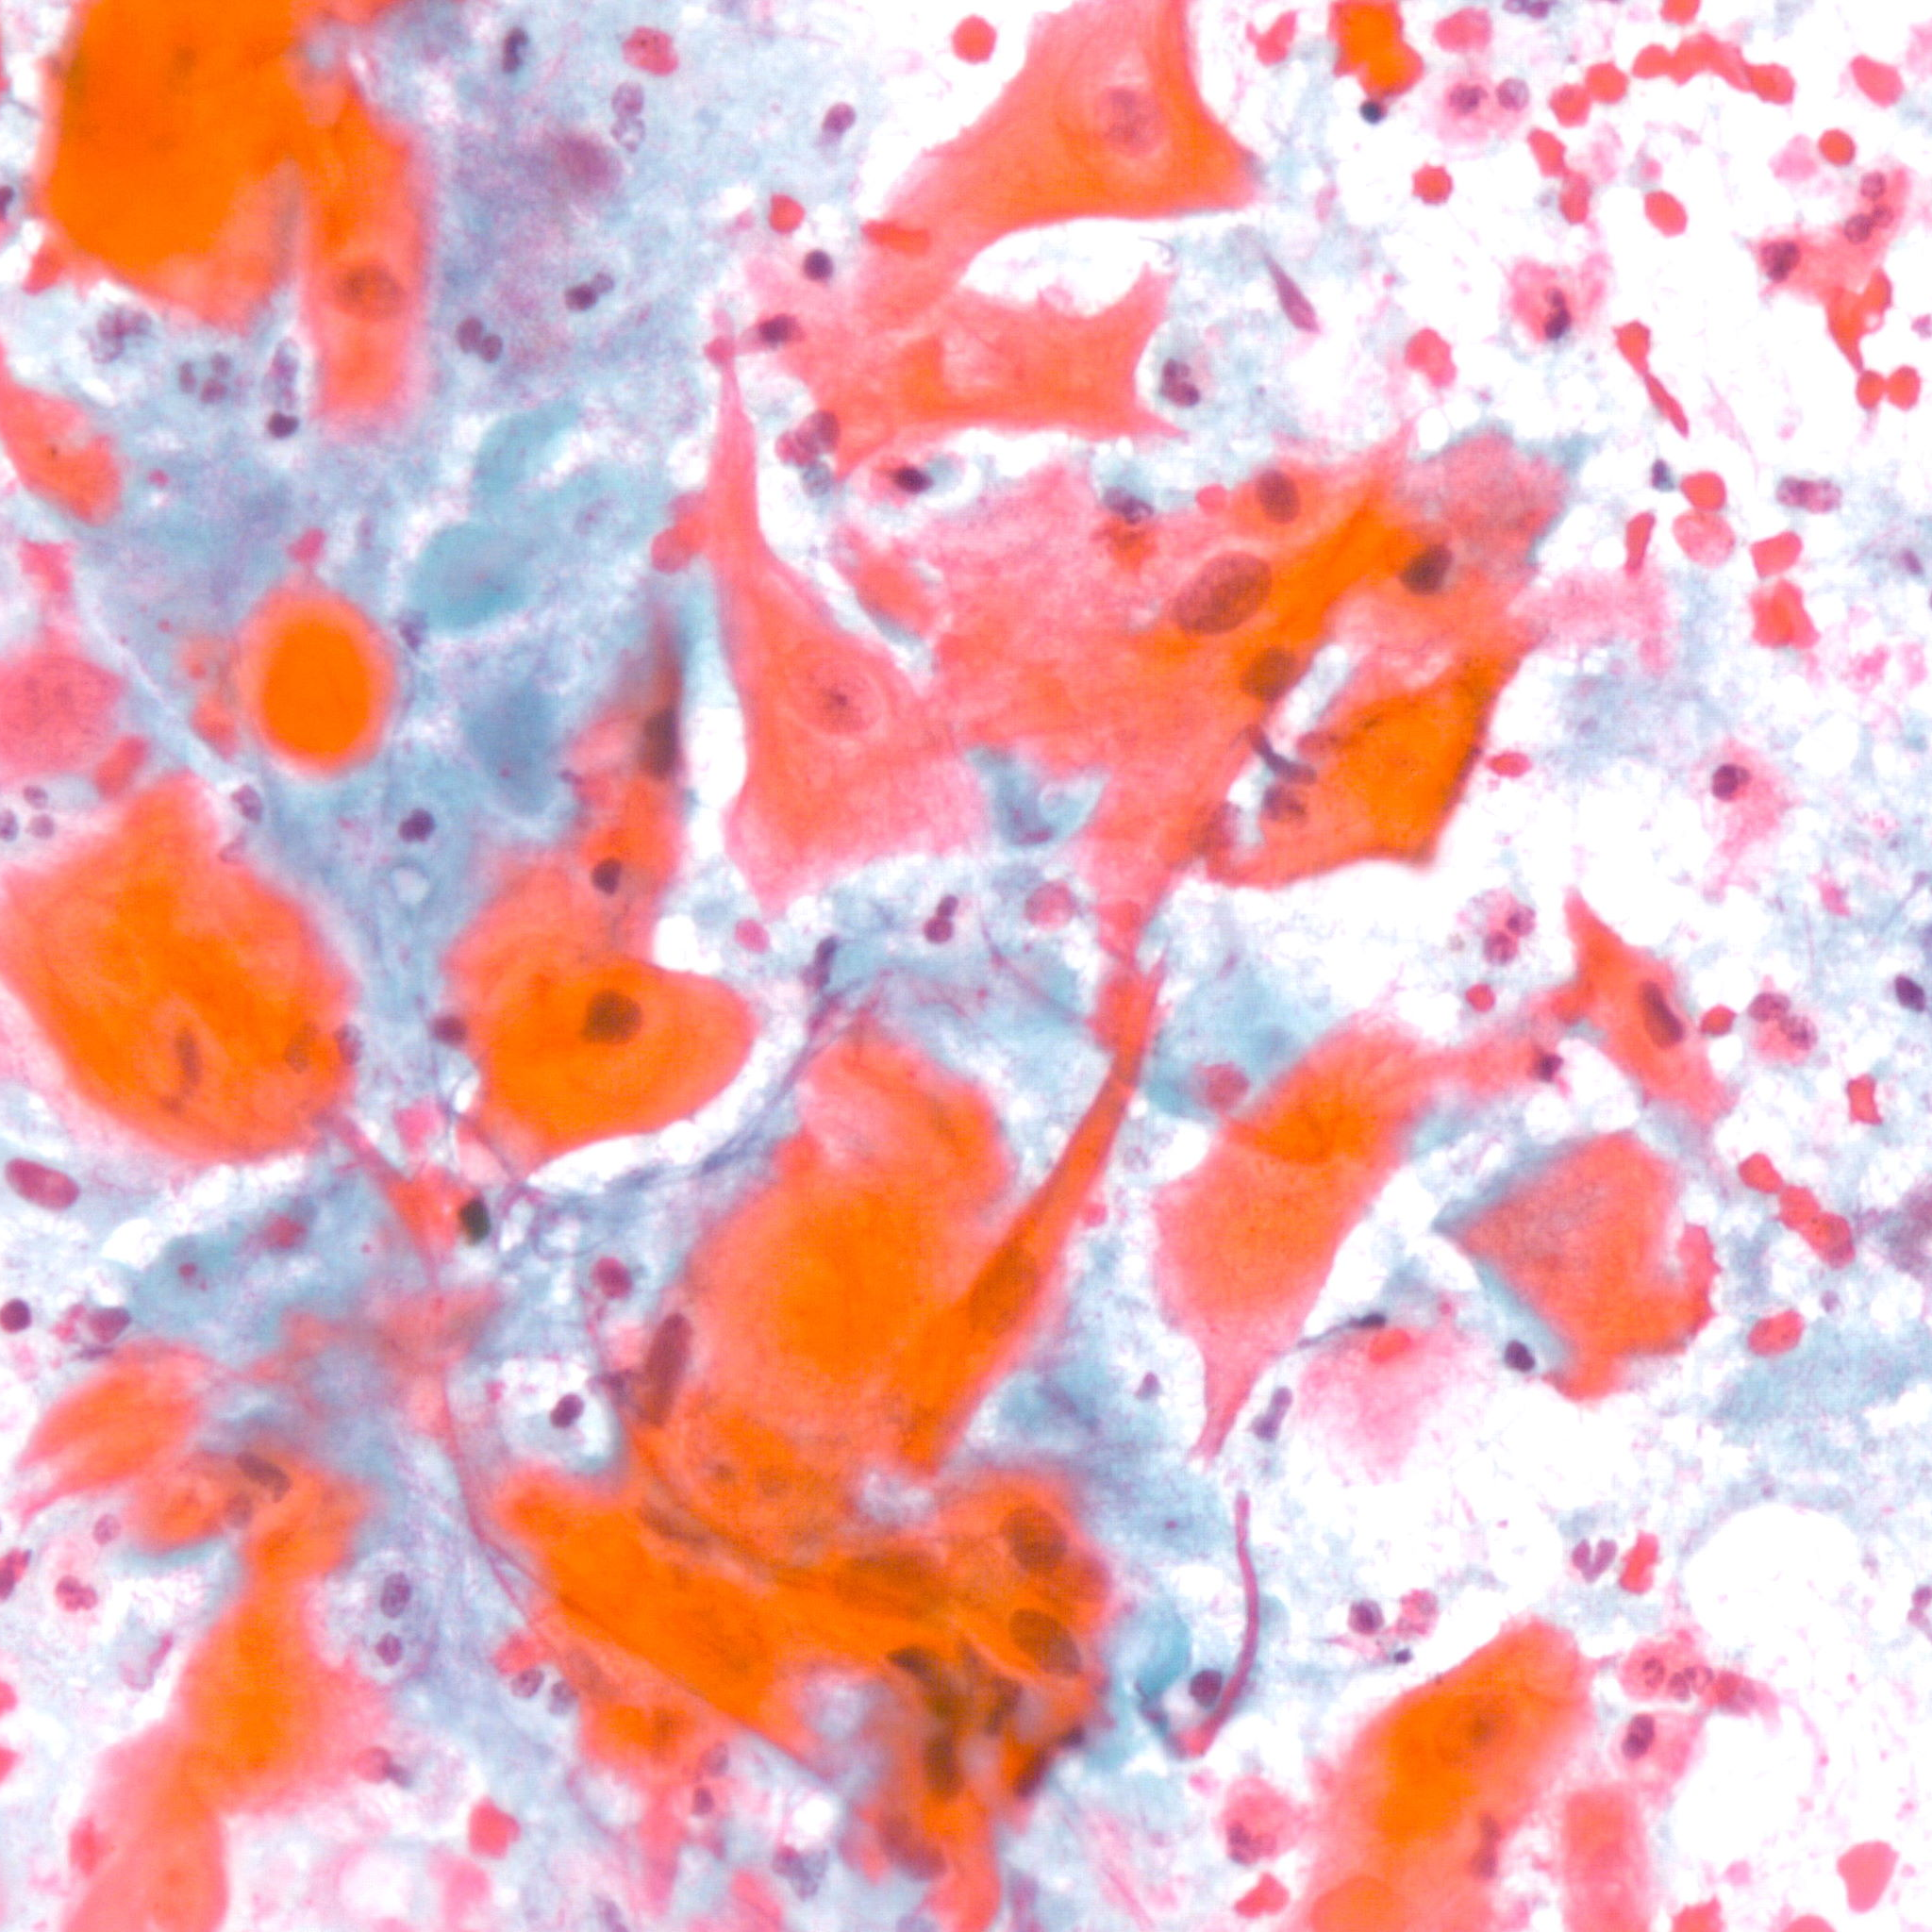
Oral exfoliative cytology (brush sample), Papanicolaou stain.
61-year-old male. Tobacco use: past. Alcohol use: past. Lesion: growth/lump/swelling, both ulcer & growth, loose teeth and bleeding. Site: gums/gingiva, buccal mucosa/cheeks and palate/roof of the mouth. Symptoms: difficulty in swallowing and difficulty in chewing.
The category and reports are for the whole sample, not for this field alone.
Sample category IV (scale I to IV): malignant cells with marked atypia.
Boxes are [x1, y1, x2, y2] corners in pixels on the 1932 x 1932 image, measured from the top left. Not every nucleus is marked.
Nuclei: [1094, 83, 1164, 155]; [339, 263, 405, 321]; [1255, 469, 1300, 522]; [1398, 545, 1449, 593]; [1174, 548, 1272, 634]; [1239, 647, 1298, 702]; [786, 655, 880, 734]; [583, 991, 642, 1044]; [971, 1244, 1039, 1336]; [635, 1315, 693, 1427]; [1002, 1508, 1065, 1573]; [1010, 1611, 1081, 1676]
First report, for the patient: Squamous cell carcinoma.
Second report, for this slide: Malignant and atypia cells are seen; SCC.